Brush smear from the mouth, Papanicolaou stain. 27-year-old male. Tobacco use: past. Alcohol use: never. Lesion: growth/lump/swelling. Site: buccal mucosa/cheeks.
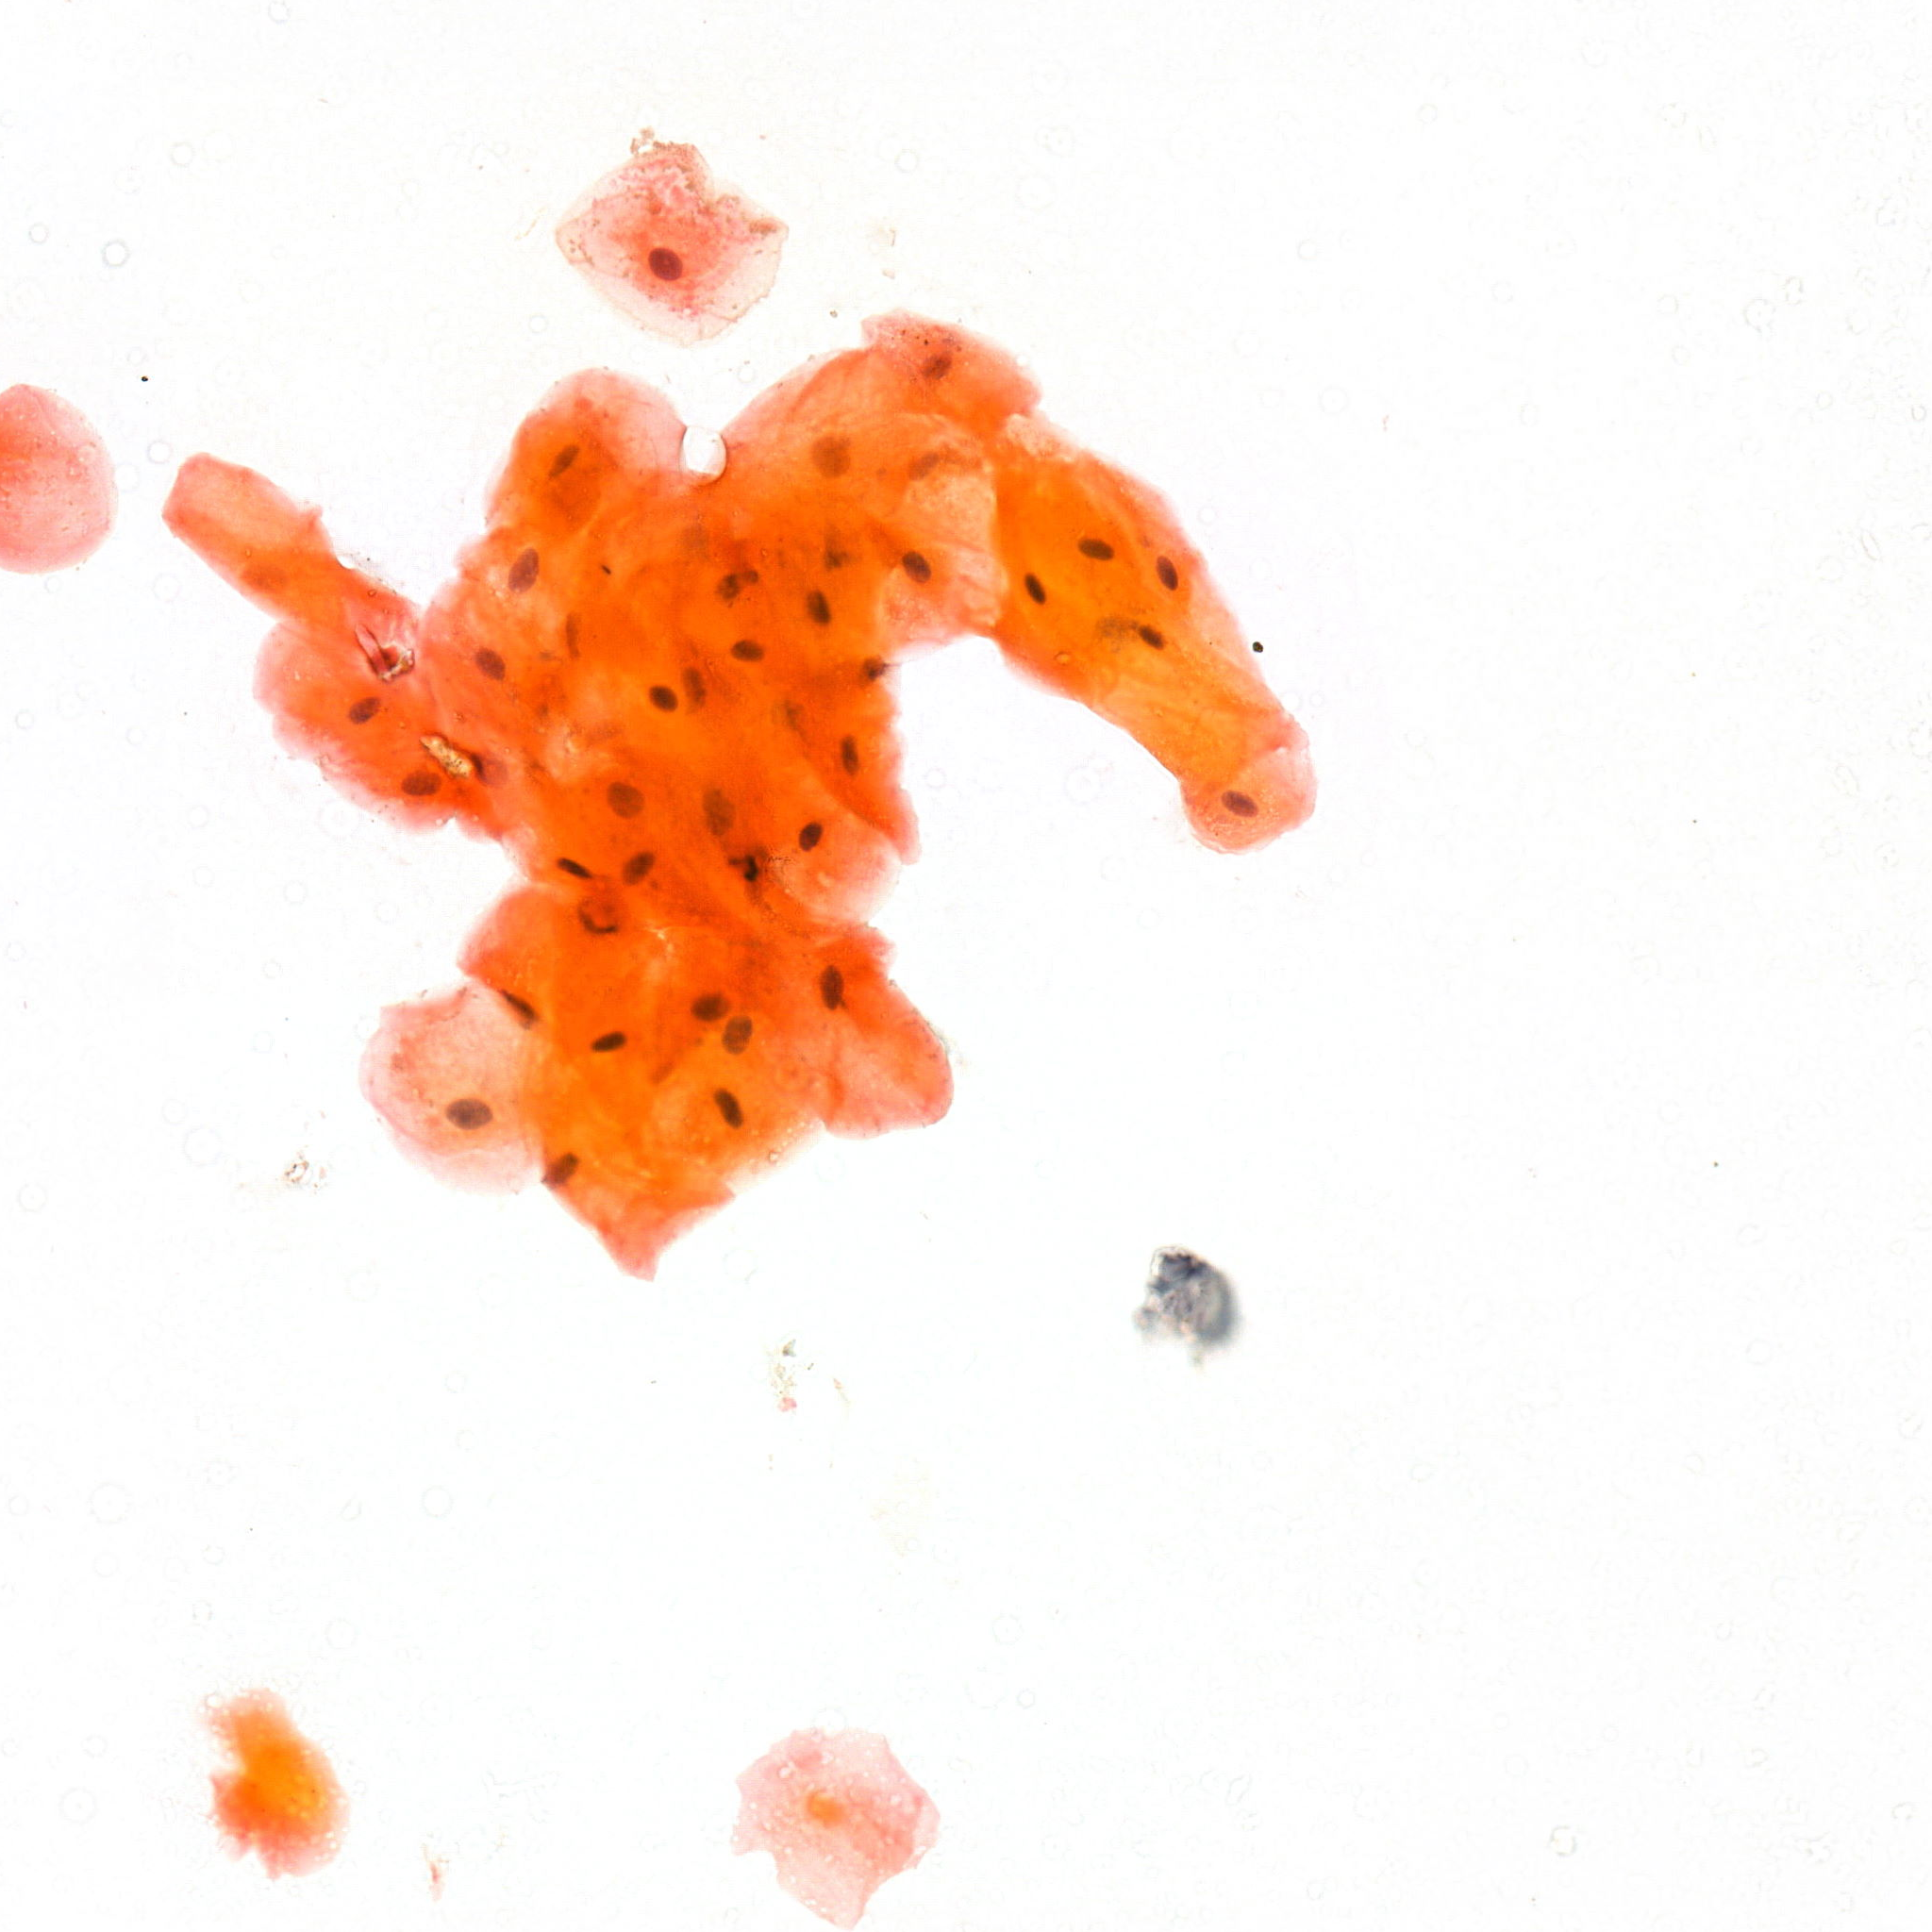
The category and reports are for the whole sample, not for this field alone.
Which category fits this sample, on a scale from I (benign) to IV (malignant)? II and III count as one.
Category I: benign squamous cells without atypia.
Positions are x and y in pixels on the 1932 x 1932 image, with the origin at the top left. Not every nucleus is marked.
Nuclei: x=665, y=264; x=831, y=455; x=564, y=462; x=922, y=467; x=1096, y=549; x=916, y=567; x=523, y=570; x=1167, y=574; x=1035, y=588; x=818, y=607; x=1150, y=637; x=747, y=651; x=489, y=664; x=695, y=690; x=663, y=698; x=364, y=710; x=850, y=755; x=421, y=783; x=625, y=799; x=1240, y=804; x=719, y=814; x=810, y=836; x=638, y=867; x=832, y=987; x=709, y=1007; x=737, y=1035; x=608, y=1042; x=728, y=1108; x=468, y=1113; x=563, y=1169
Patient's initial cytology report: Normal.
Review of this slide: Normal, stain not good.